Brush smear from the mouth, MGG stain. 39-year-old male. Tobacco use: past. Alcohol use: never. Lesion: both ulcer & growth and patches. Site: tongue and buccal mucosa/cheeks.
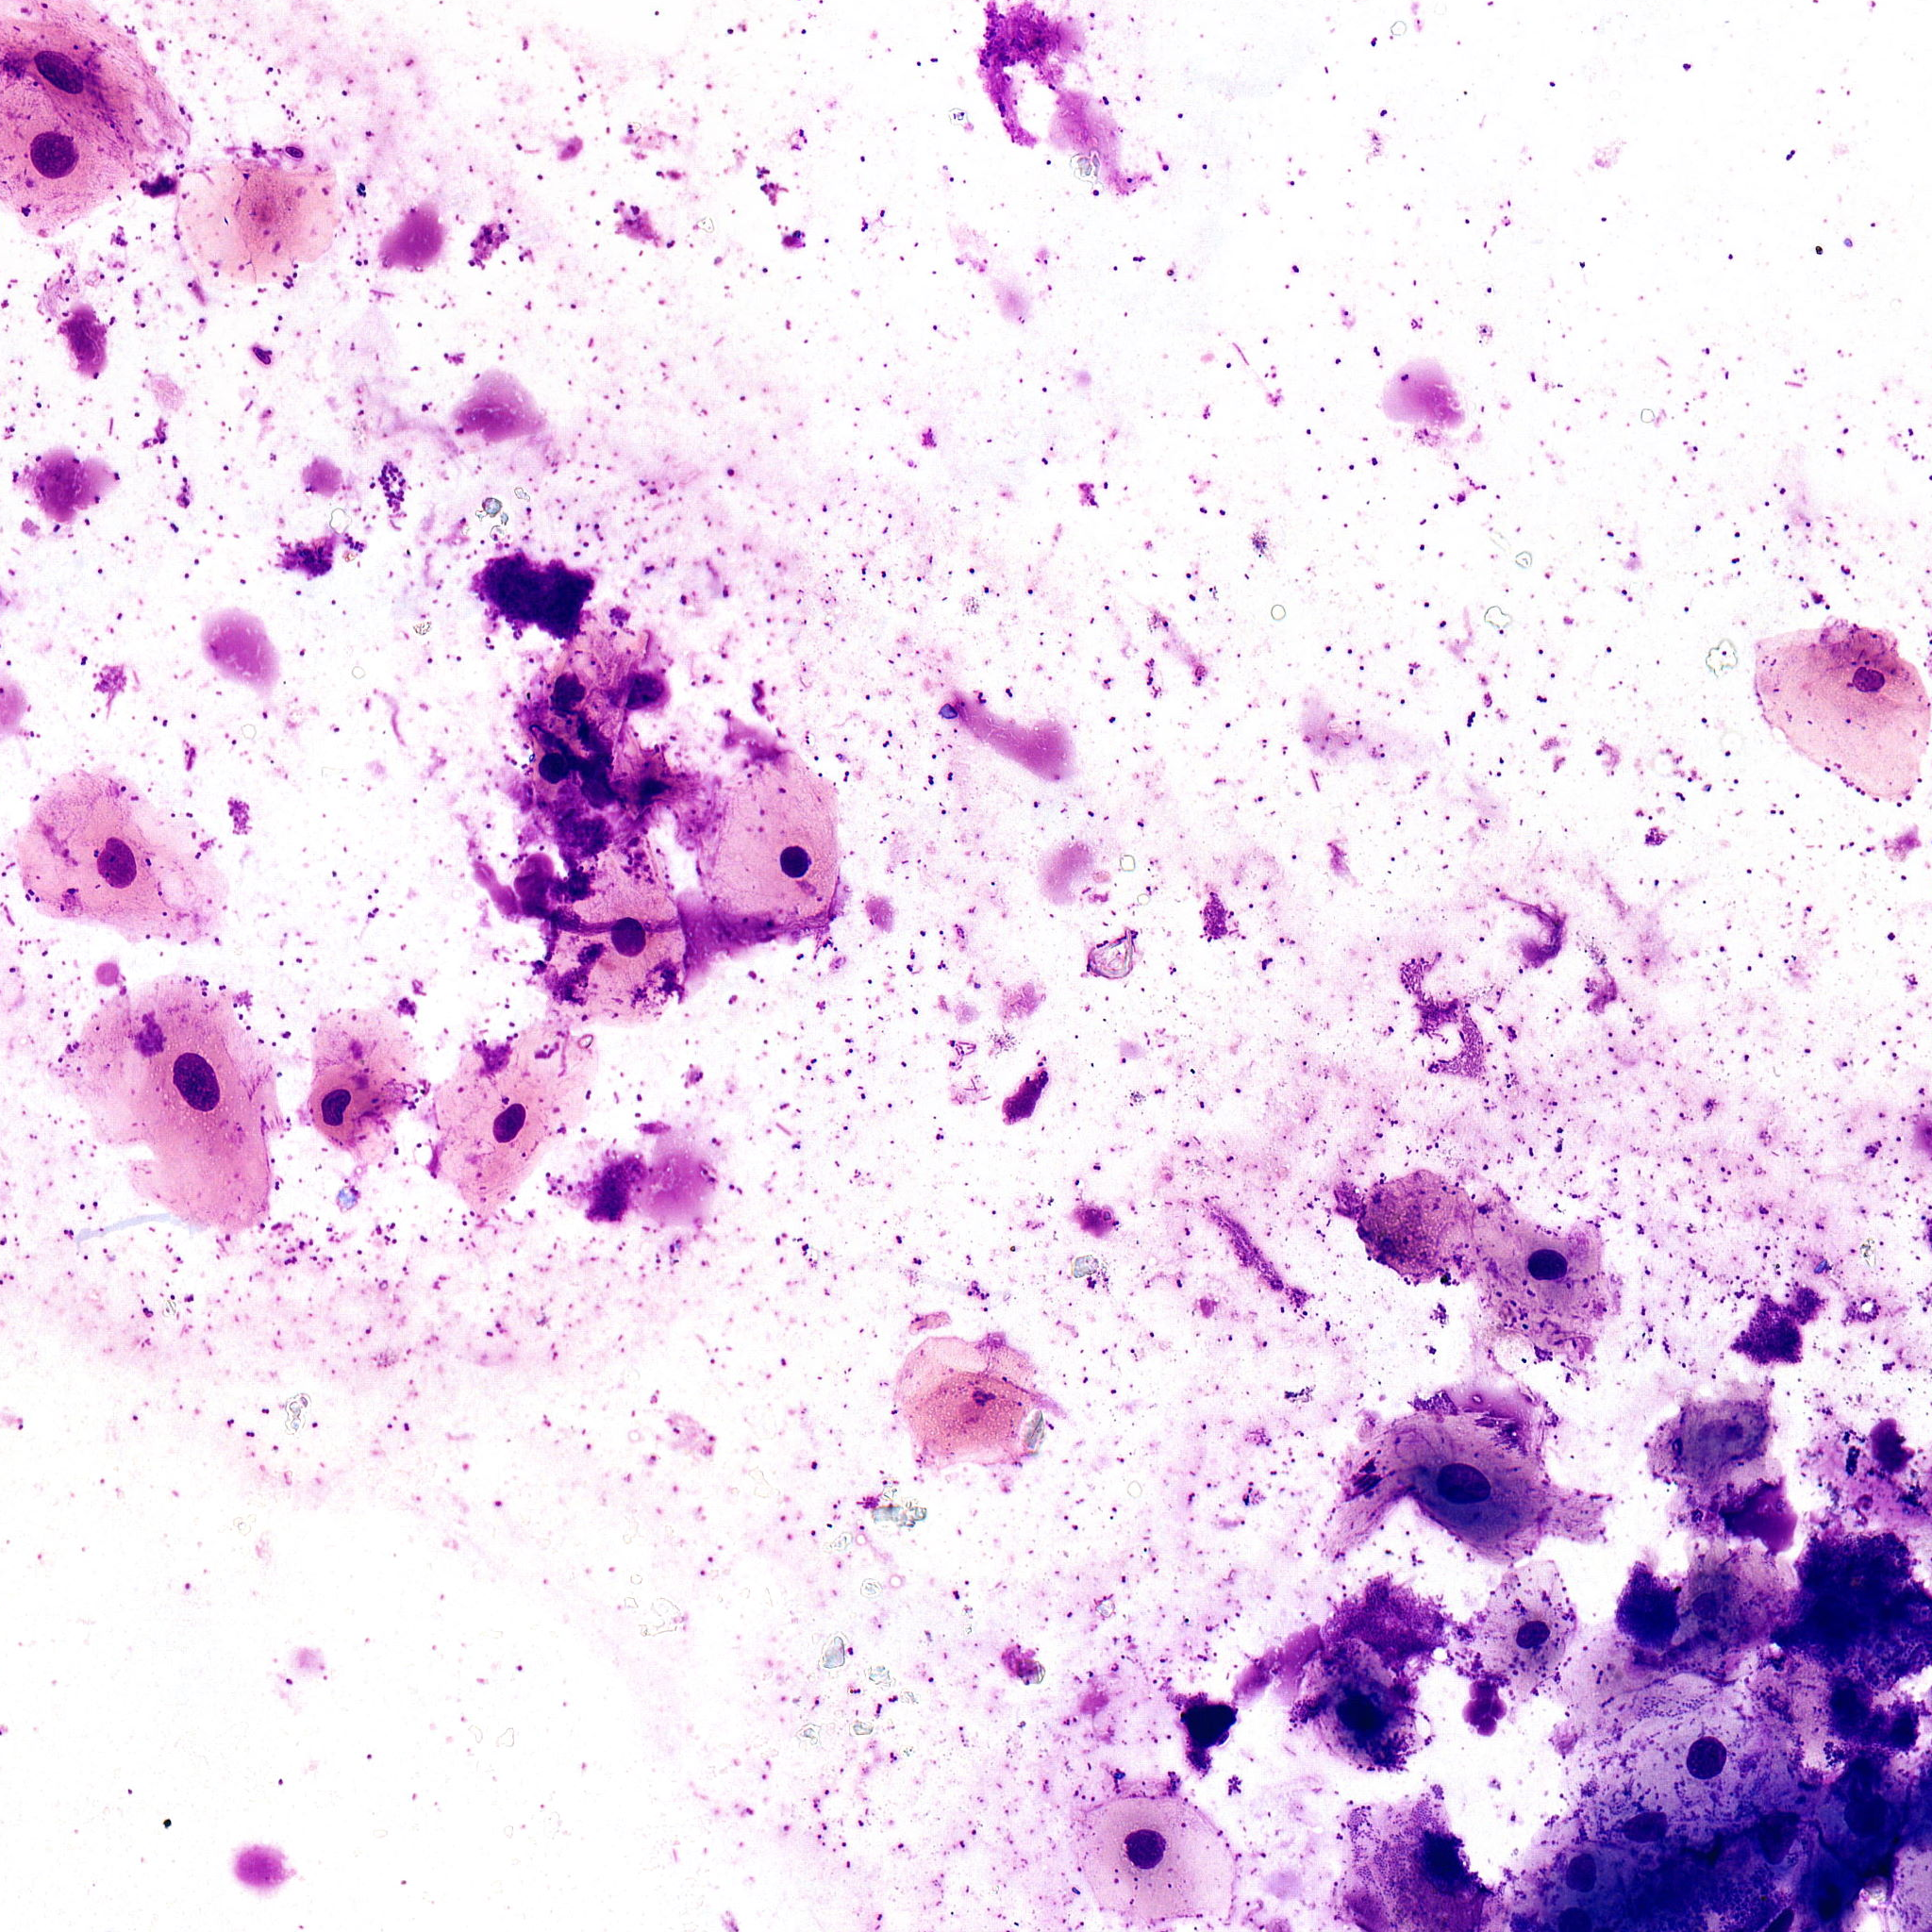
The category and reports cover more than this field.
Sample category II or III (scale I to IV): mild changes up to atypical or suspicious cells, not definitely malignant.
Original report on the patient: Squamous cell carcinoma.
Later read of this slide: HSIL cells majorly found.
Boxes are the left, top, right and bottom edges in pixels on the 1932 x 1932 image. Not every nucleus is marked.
Nuclei: left=33, top=50, right=84, bottom=93; left=30, top=131, right=77, bottom=178; left=1853, top=667, right=1884, bottom=691; left=540, top=753, right=568, bottom=782; left=575, top=819, right=610, bottom=852; left=780, top=845, right=810, bottom=877; left=96, top=838, right=136, bottom=888; left=610, top=917, right=645, bottom=956; left=173, top=1053, right=219, bottom=1111; left=321, top=1090, right=350, bottom=1125; left=492, top=1103, right=525, bottom=1142; left=1527, top=1249, right=1567, bottom=1281; left=1438, top=1464, right=1492, bottom=1503; left=1692, top=1593, right=1720, bottom=1619; left=1516, top=1622, right=1550, bottom=1648; left=1687, top=1737, right=1727, bottom=1779; left=1845, top=1795, right=1886, bottom=1835; left=1624, top=1811, right=1668, bottom=1841; left=1757, top=1812, right=1799, bottom=1865; left=1126, top=1829, right=1165, bottom=1868; left=1567, top=1855, right=1596, bottom=1891; left=1559, top=1908, right=1591, bottom=1932